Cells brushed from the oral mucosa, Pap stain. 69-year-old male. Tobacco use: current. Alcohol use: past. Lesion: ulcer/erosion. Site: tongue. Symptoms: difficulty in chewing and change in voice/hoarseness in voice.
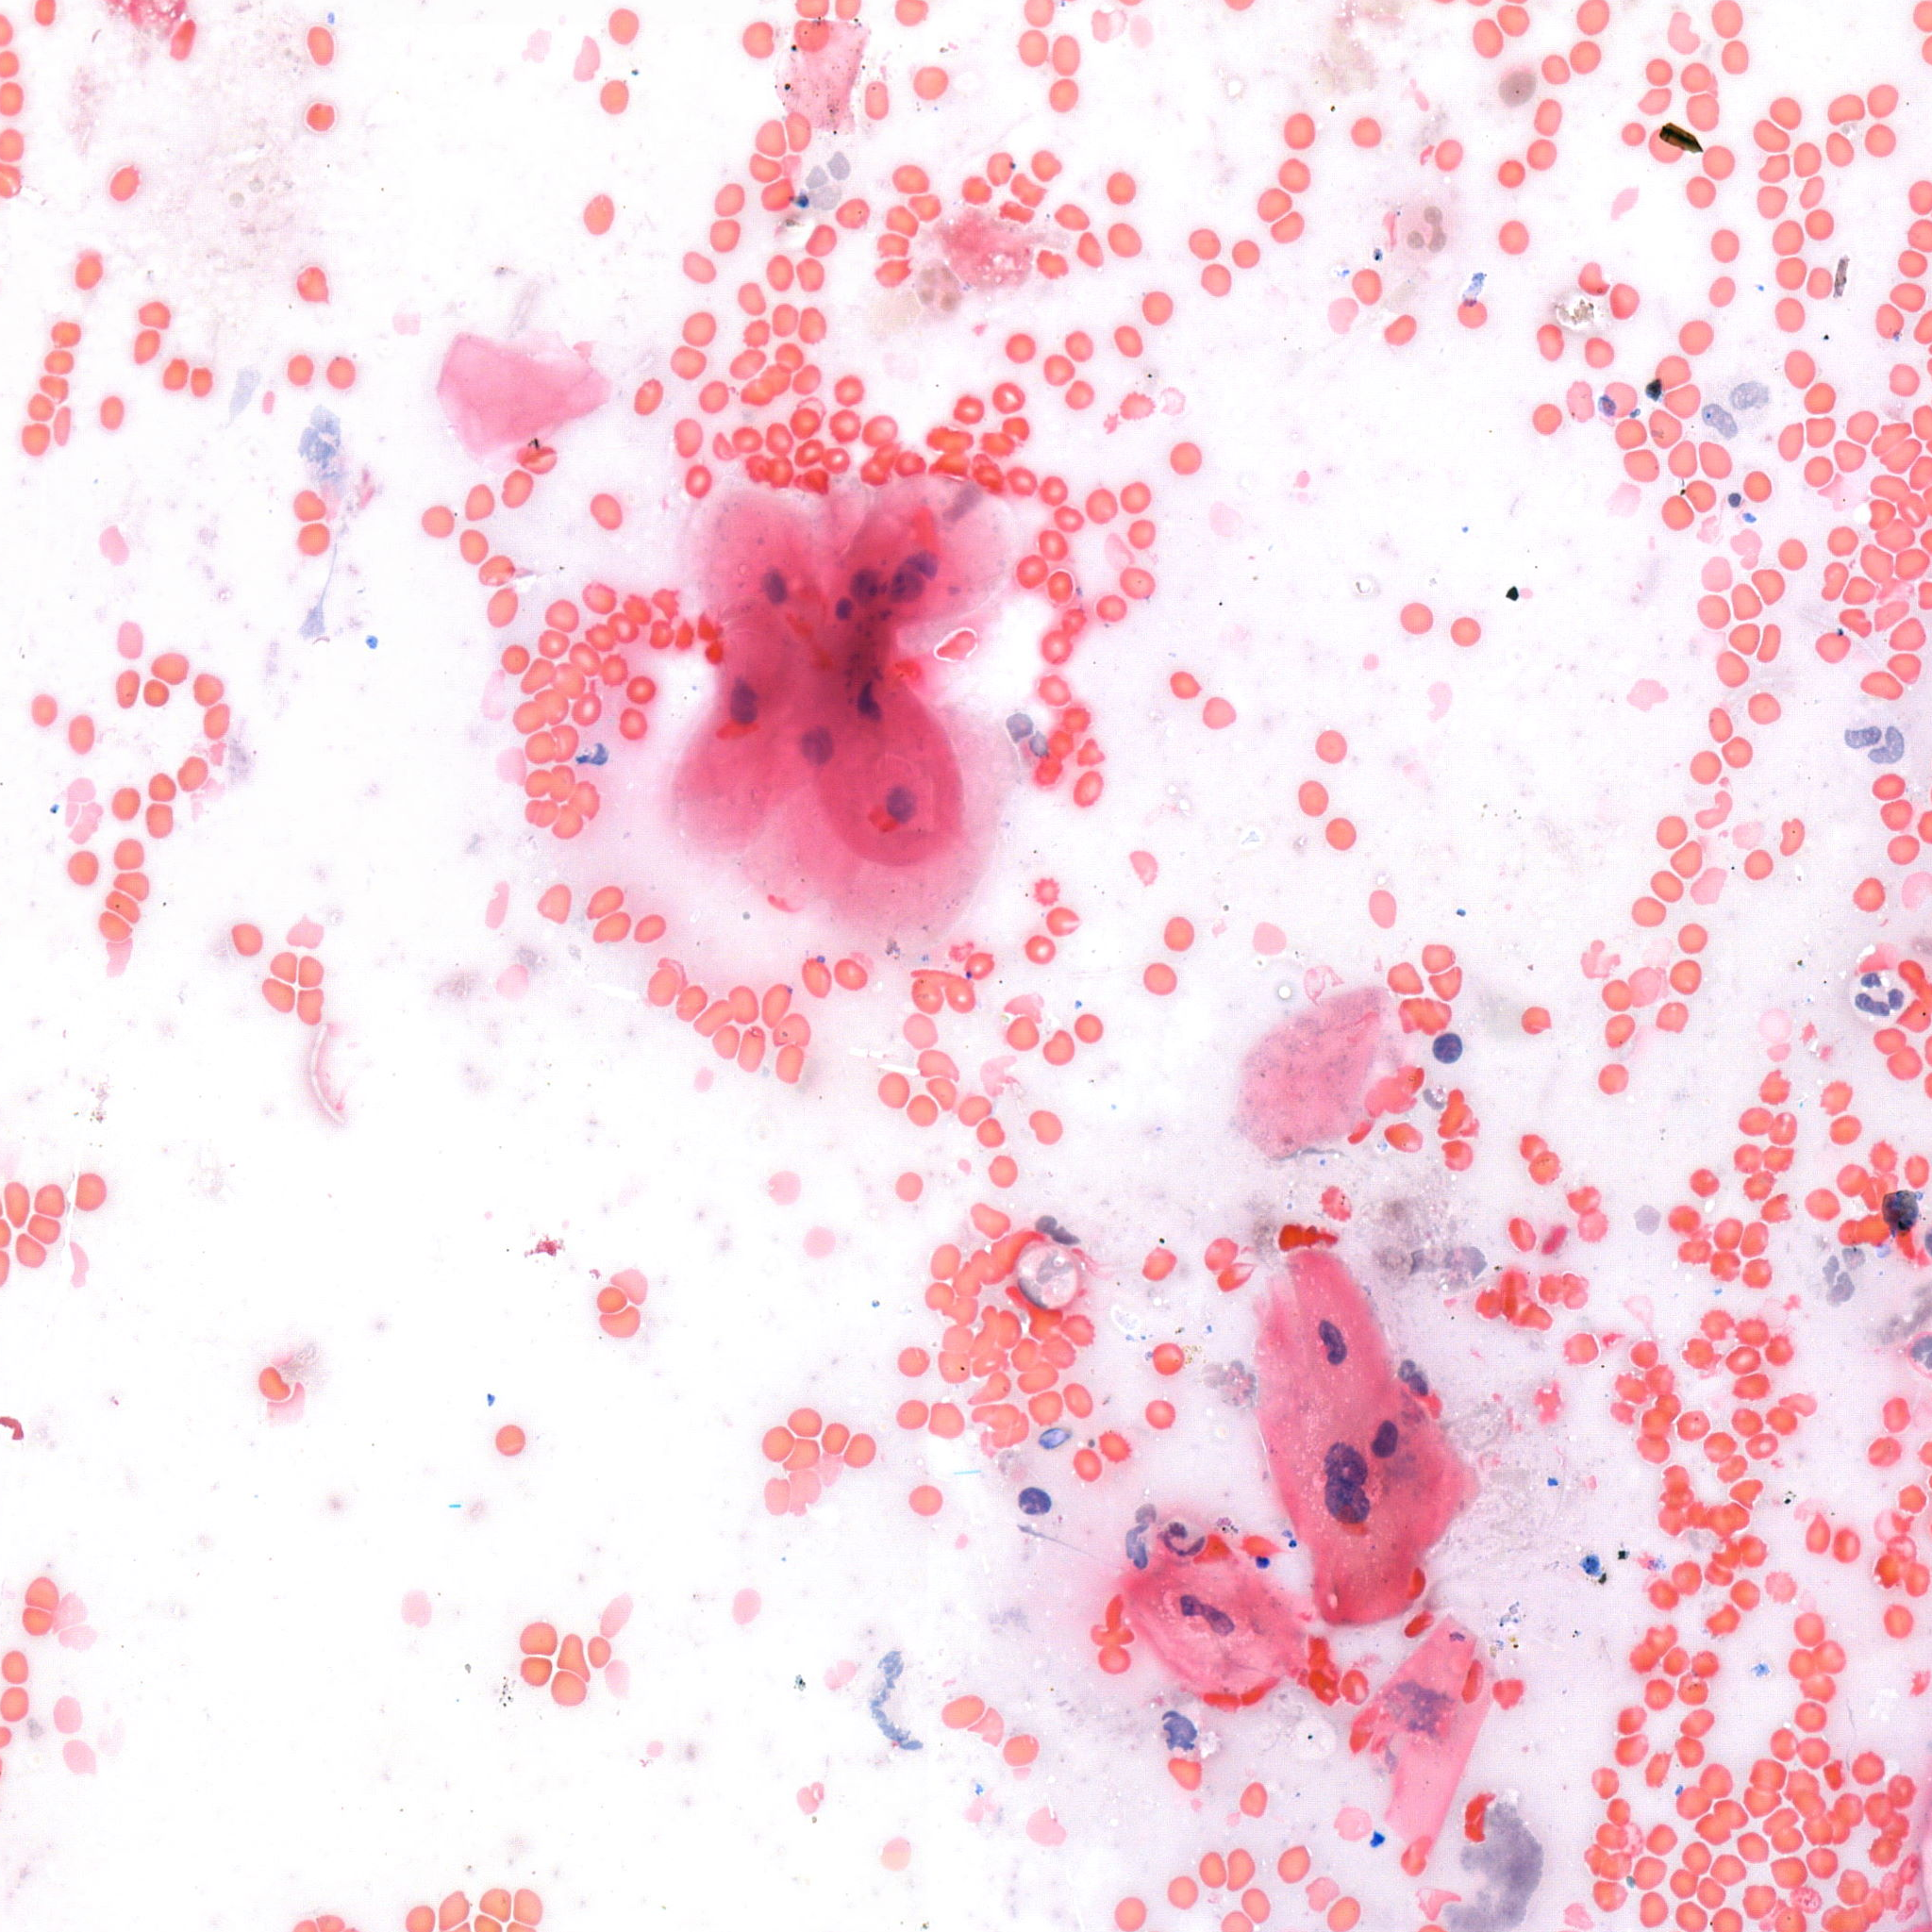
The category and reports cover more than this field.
The sample was graded category II or III on a scale from I to IV: mild changes up to atypical or suspicious cells, not definitely malignant.
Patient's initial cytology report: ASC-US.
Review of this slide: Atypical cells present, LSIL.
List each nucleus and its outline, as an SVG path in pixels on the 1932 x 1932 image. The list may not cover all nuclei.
1. Nucleus: d="M765 578L766 596L774 602H782L786 597V587L782 577L777 573H772Z"
2. Nucleus: d="M730 693V717L741 722L754 721L757 714V695L754 691L744 681L737 680Z"
3. Nucleus: d="M800 741L802 754L813 765H821L832 755L833 743L831 735L824 727L817 726L808 730L802 735Z"
4. Nucleus: d="M888 801L891 815L900 822L906 821L912 814L915 808L913 797L908 792L900 789L896 790Z"
5. Nucleus: d="M1371 1444L1377 1454L1384 1457L1391 1456L1397 1444V1434L1394 1427L1391 1424H1385L1377 1430Z"
6. Nucleus: d="M1326 1484L1328 1507L1340 1521H1357L1367 1515L1369 1512V1500L1367 1494L1360 1488L1350 1484L1346 1480H1330Z"